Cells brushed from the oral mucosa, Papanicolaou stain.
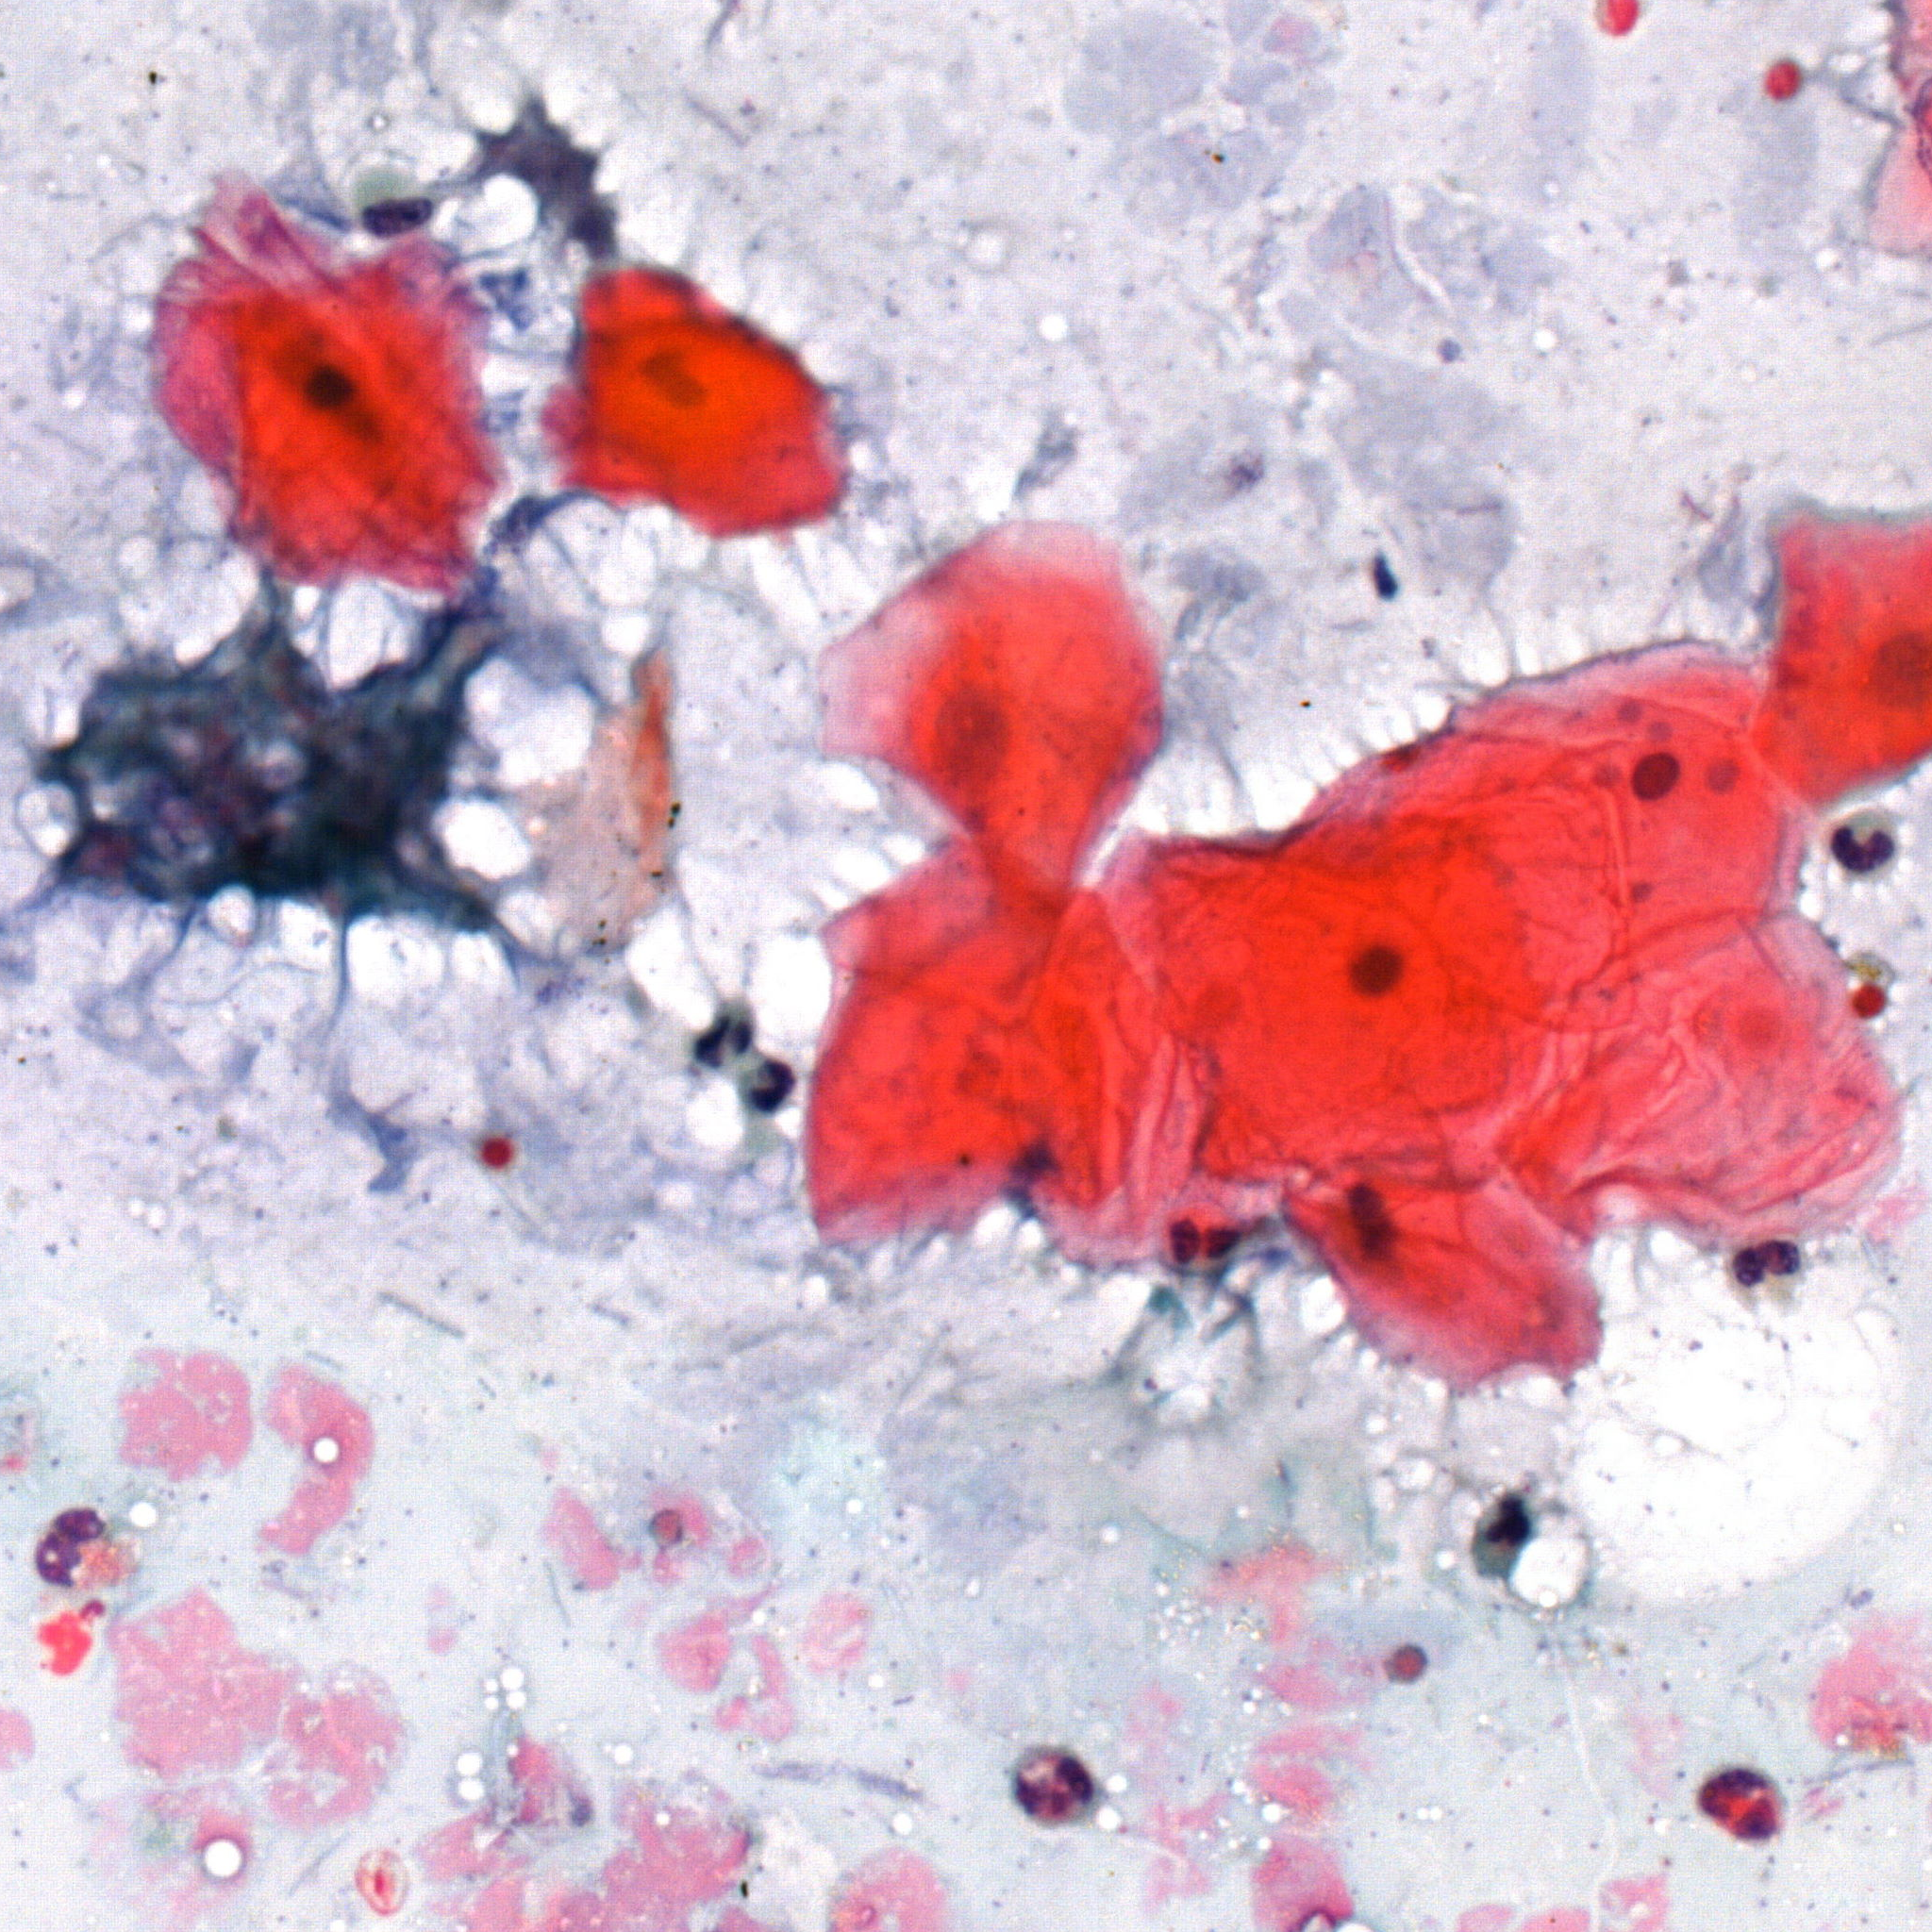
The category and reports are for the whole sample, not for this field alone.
The sample was graded category I on a scale from I to IV: benign squamous cells without atypia.
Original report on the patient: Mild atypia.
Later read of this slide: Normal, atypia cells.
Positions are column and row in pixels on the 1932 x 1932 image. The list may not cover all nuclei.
Nuclei: column 675, row 382; column 329, row 388; column 1899, row 673; column 968, row 738; column 1656, row 776; column 1375, row 971